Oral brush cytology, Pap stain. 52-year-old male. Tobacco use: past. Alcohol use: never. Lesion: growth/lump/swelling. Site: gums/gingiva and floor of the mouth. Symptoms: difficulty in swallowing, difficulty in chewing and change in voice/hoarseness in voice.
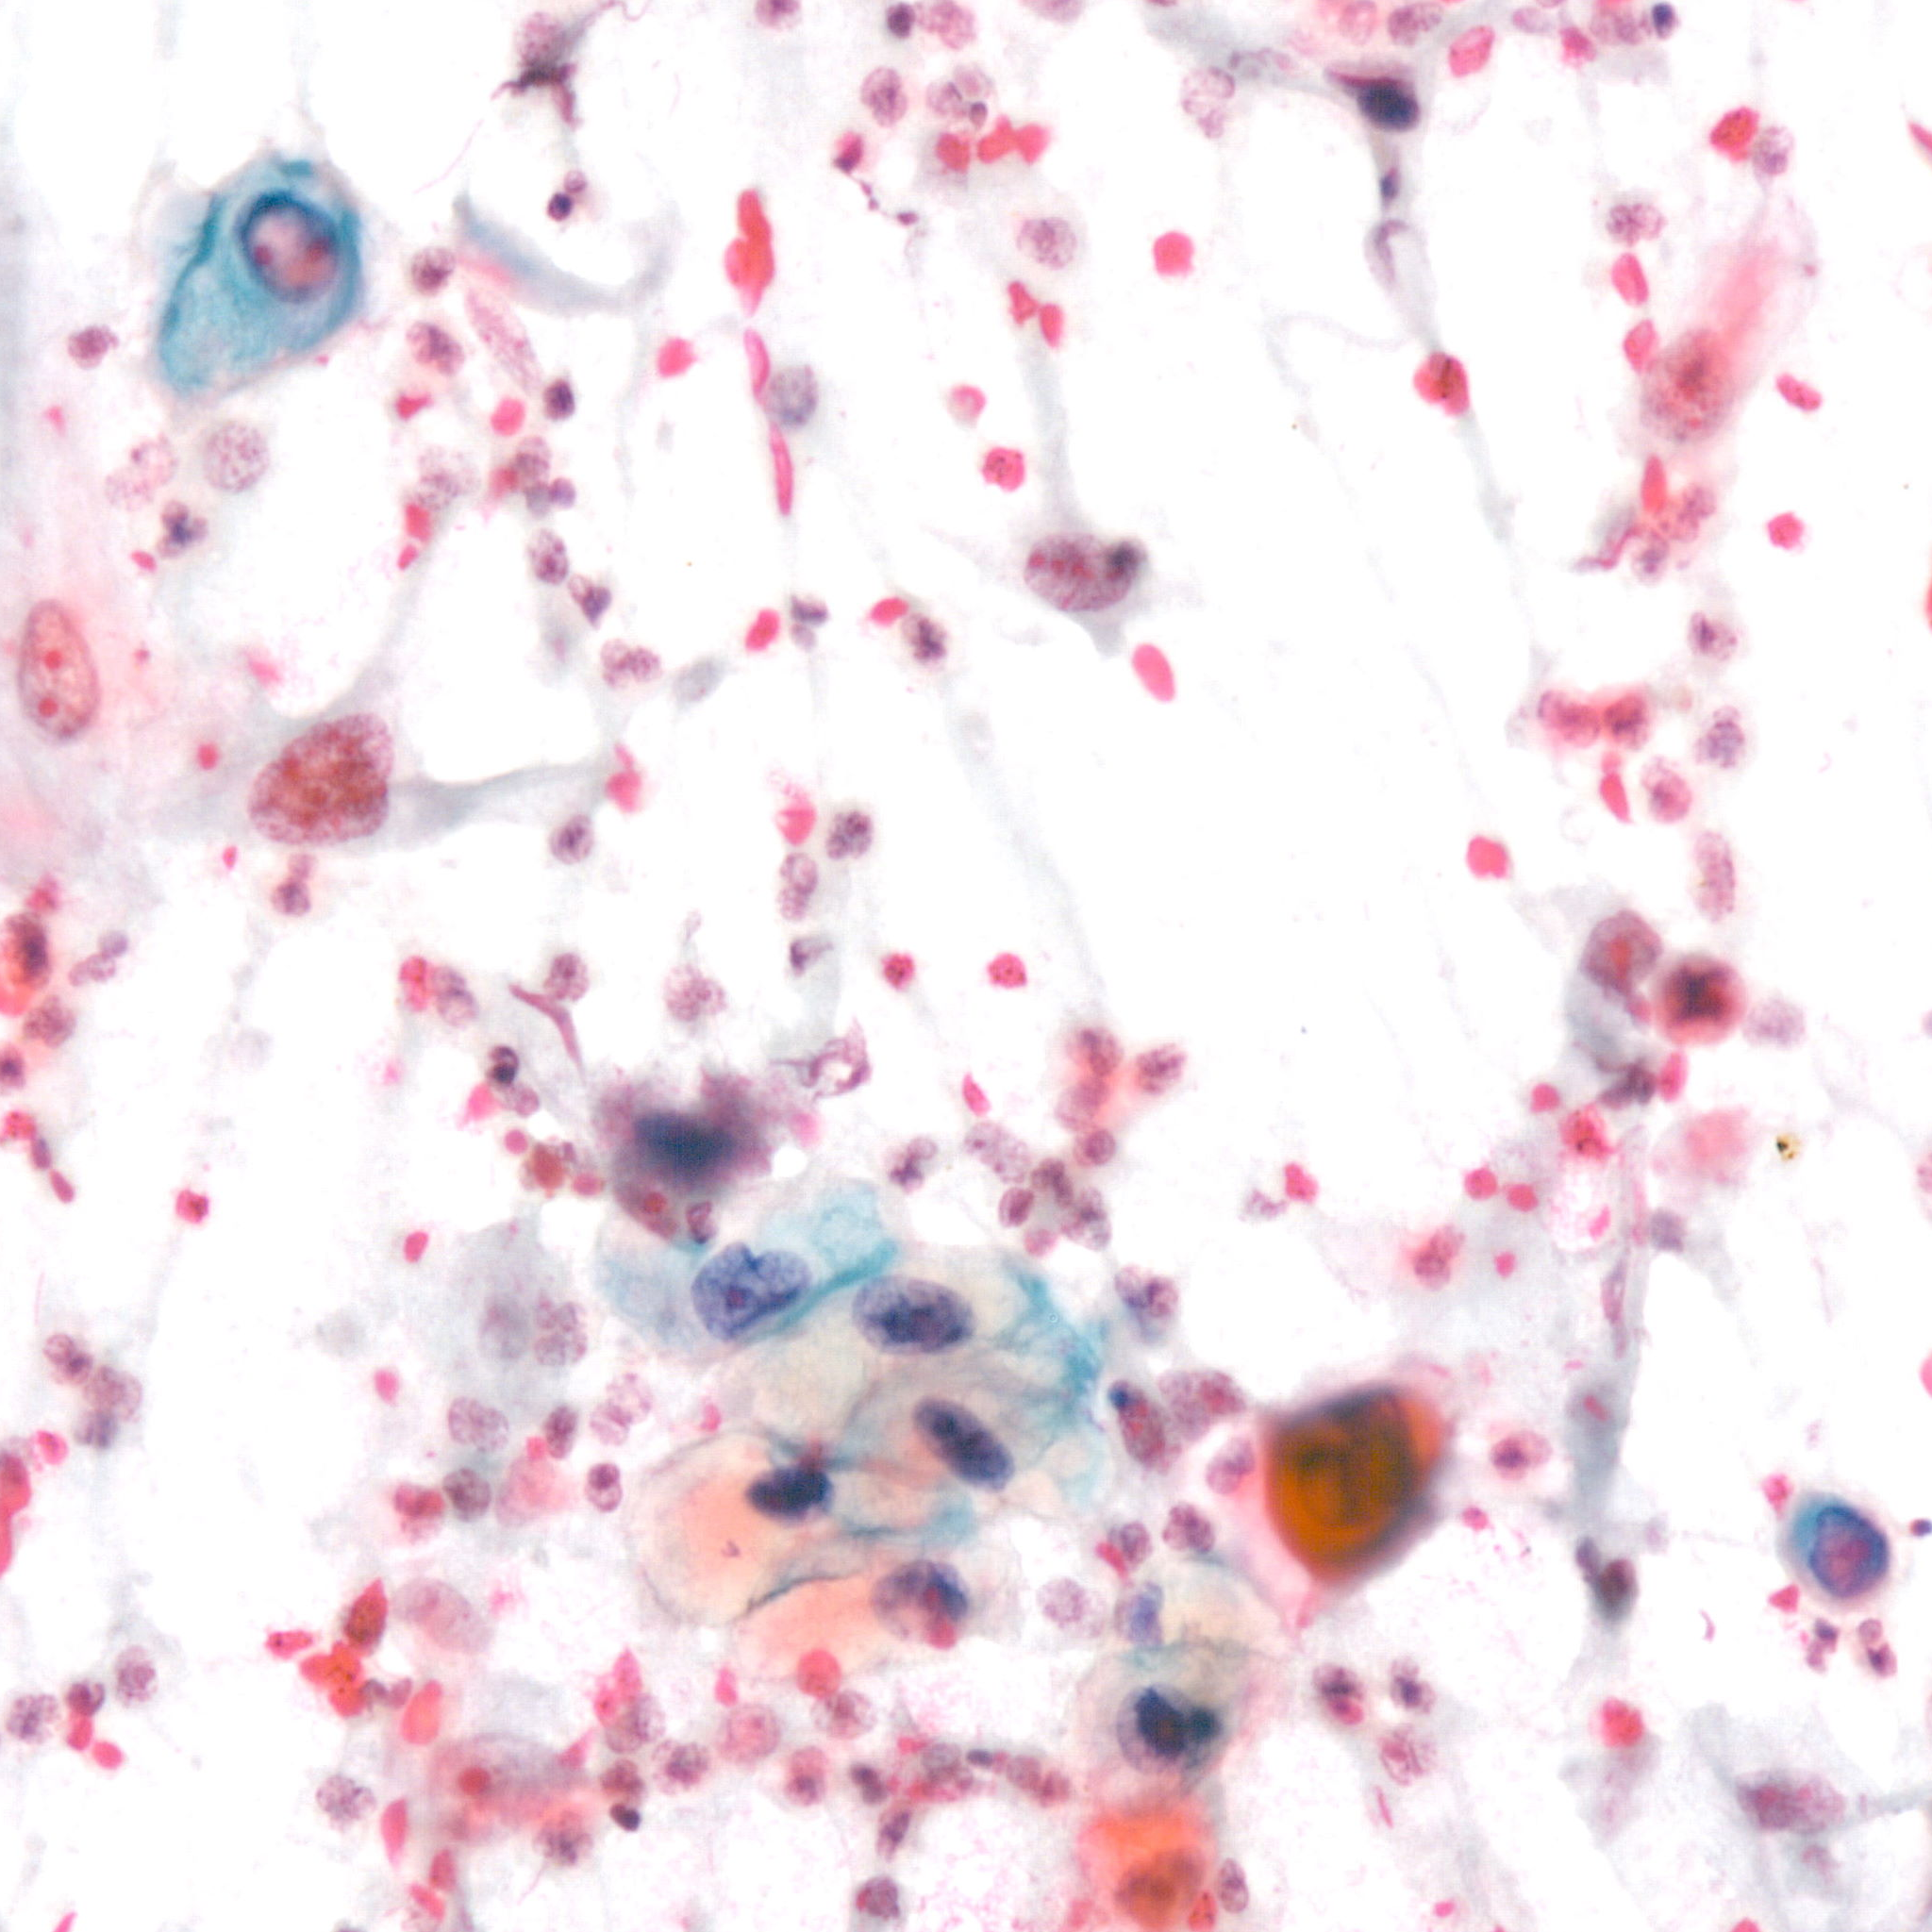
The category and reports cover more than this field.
Sample category IV (scale I to IV): malignant cells.
First report, for the patient: Squamous cell carcinoma.
Second report, for this slide: Cell scant, binucleation, crumpled chromatin visible; SCC.
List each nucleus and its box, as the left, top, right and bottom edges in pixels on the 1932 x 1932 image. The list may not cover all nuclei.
Nuclei: left=896, top=209, right=918, bottom=225; left=245, top=191, right=333, bottom=304; left=202, top=426, right=271, bottom=489; left=18, top=607, right=99, bottom=732; left=694, top=1241, right=808, bottom=1338; left=855, top=1274, right=971, bottom=1357; left=914, top=1397, right=1005, bottom=1486; left=1811, top=1508, right=1882, bottom=1594; left=873, top=1567, right=964, bottom=1641